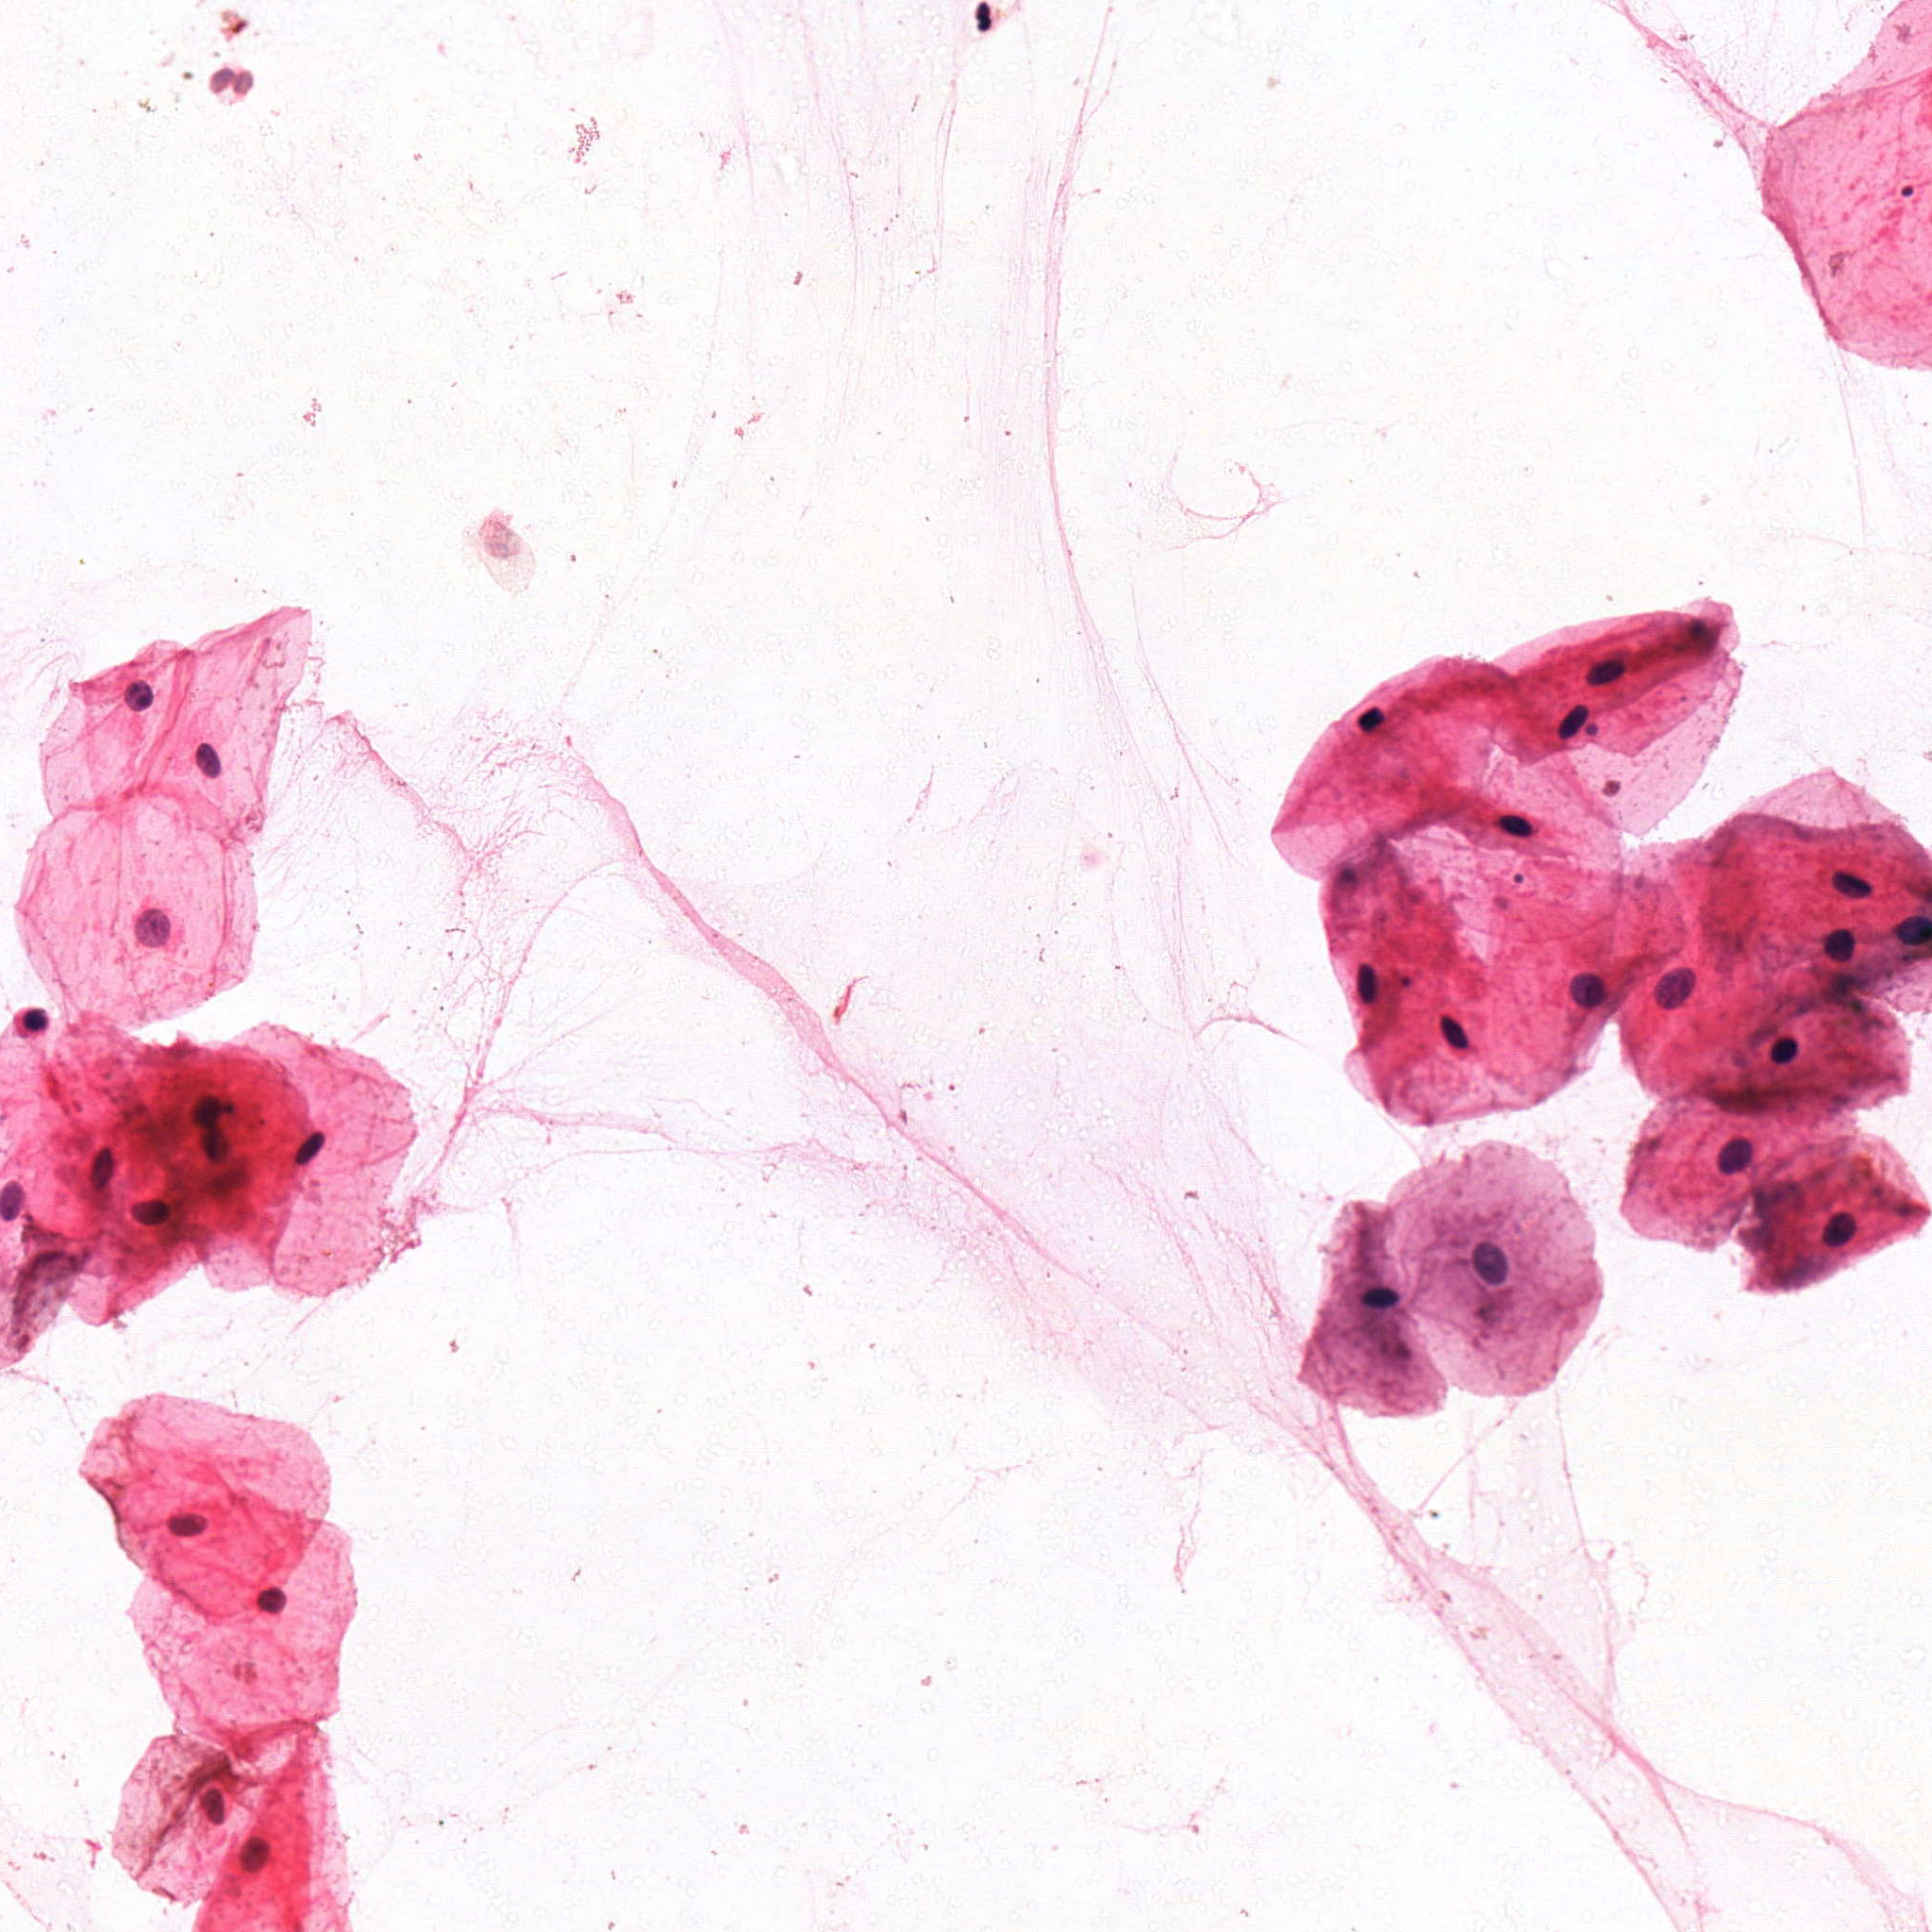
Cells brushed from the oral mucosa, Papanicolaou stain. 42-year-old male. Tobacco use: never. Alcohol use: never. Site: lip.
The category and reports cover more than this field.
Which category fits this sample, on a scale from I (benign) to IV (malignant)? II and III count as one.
Category I: normal or benign squamous epithelial cells, no cytological atypia.
Patient's initial cytology report: Normal.
Review of this slide: NILM.
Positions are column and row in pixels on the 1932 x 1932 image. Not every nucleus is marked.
Nuclei: column 1605, row 672; column 138, row 695; column 1372, row 720; column 1573, row 721; column 207, row 760; column 1611, row 788; column 1516, row 824; column 1851, row 884; column 152, row 927; column 1914, row 932; column 1838, row 944; column 1366, row 983; column 1674, row 987; column 1587, row 990; column 1454, row 1032; column 1784, row 1050; column 309, row 1148; column 1735, row 1156; column 102, row 1167; column 12, row 1201; column 150, row 1212; column 1839, row 1228; column 1491, row 1263; column 1380, row 1297; column 187, row 1524; column 271, row 1599; column 212, row 1807; column 256, row 1854